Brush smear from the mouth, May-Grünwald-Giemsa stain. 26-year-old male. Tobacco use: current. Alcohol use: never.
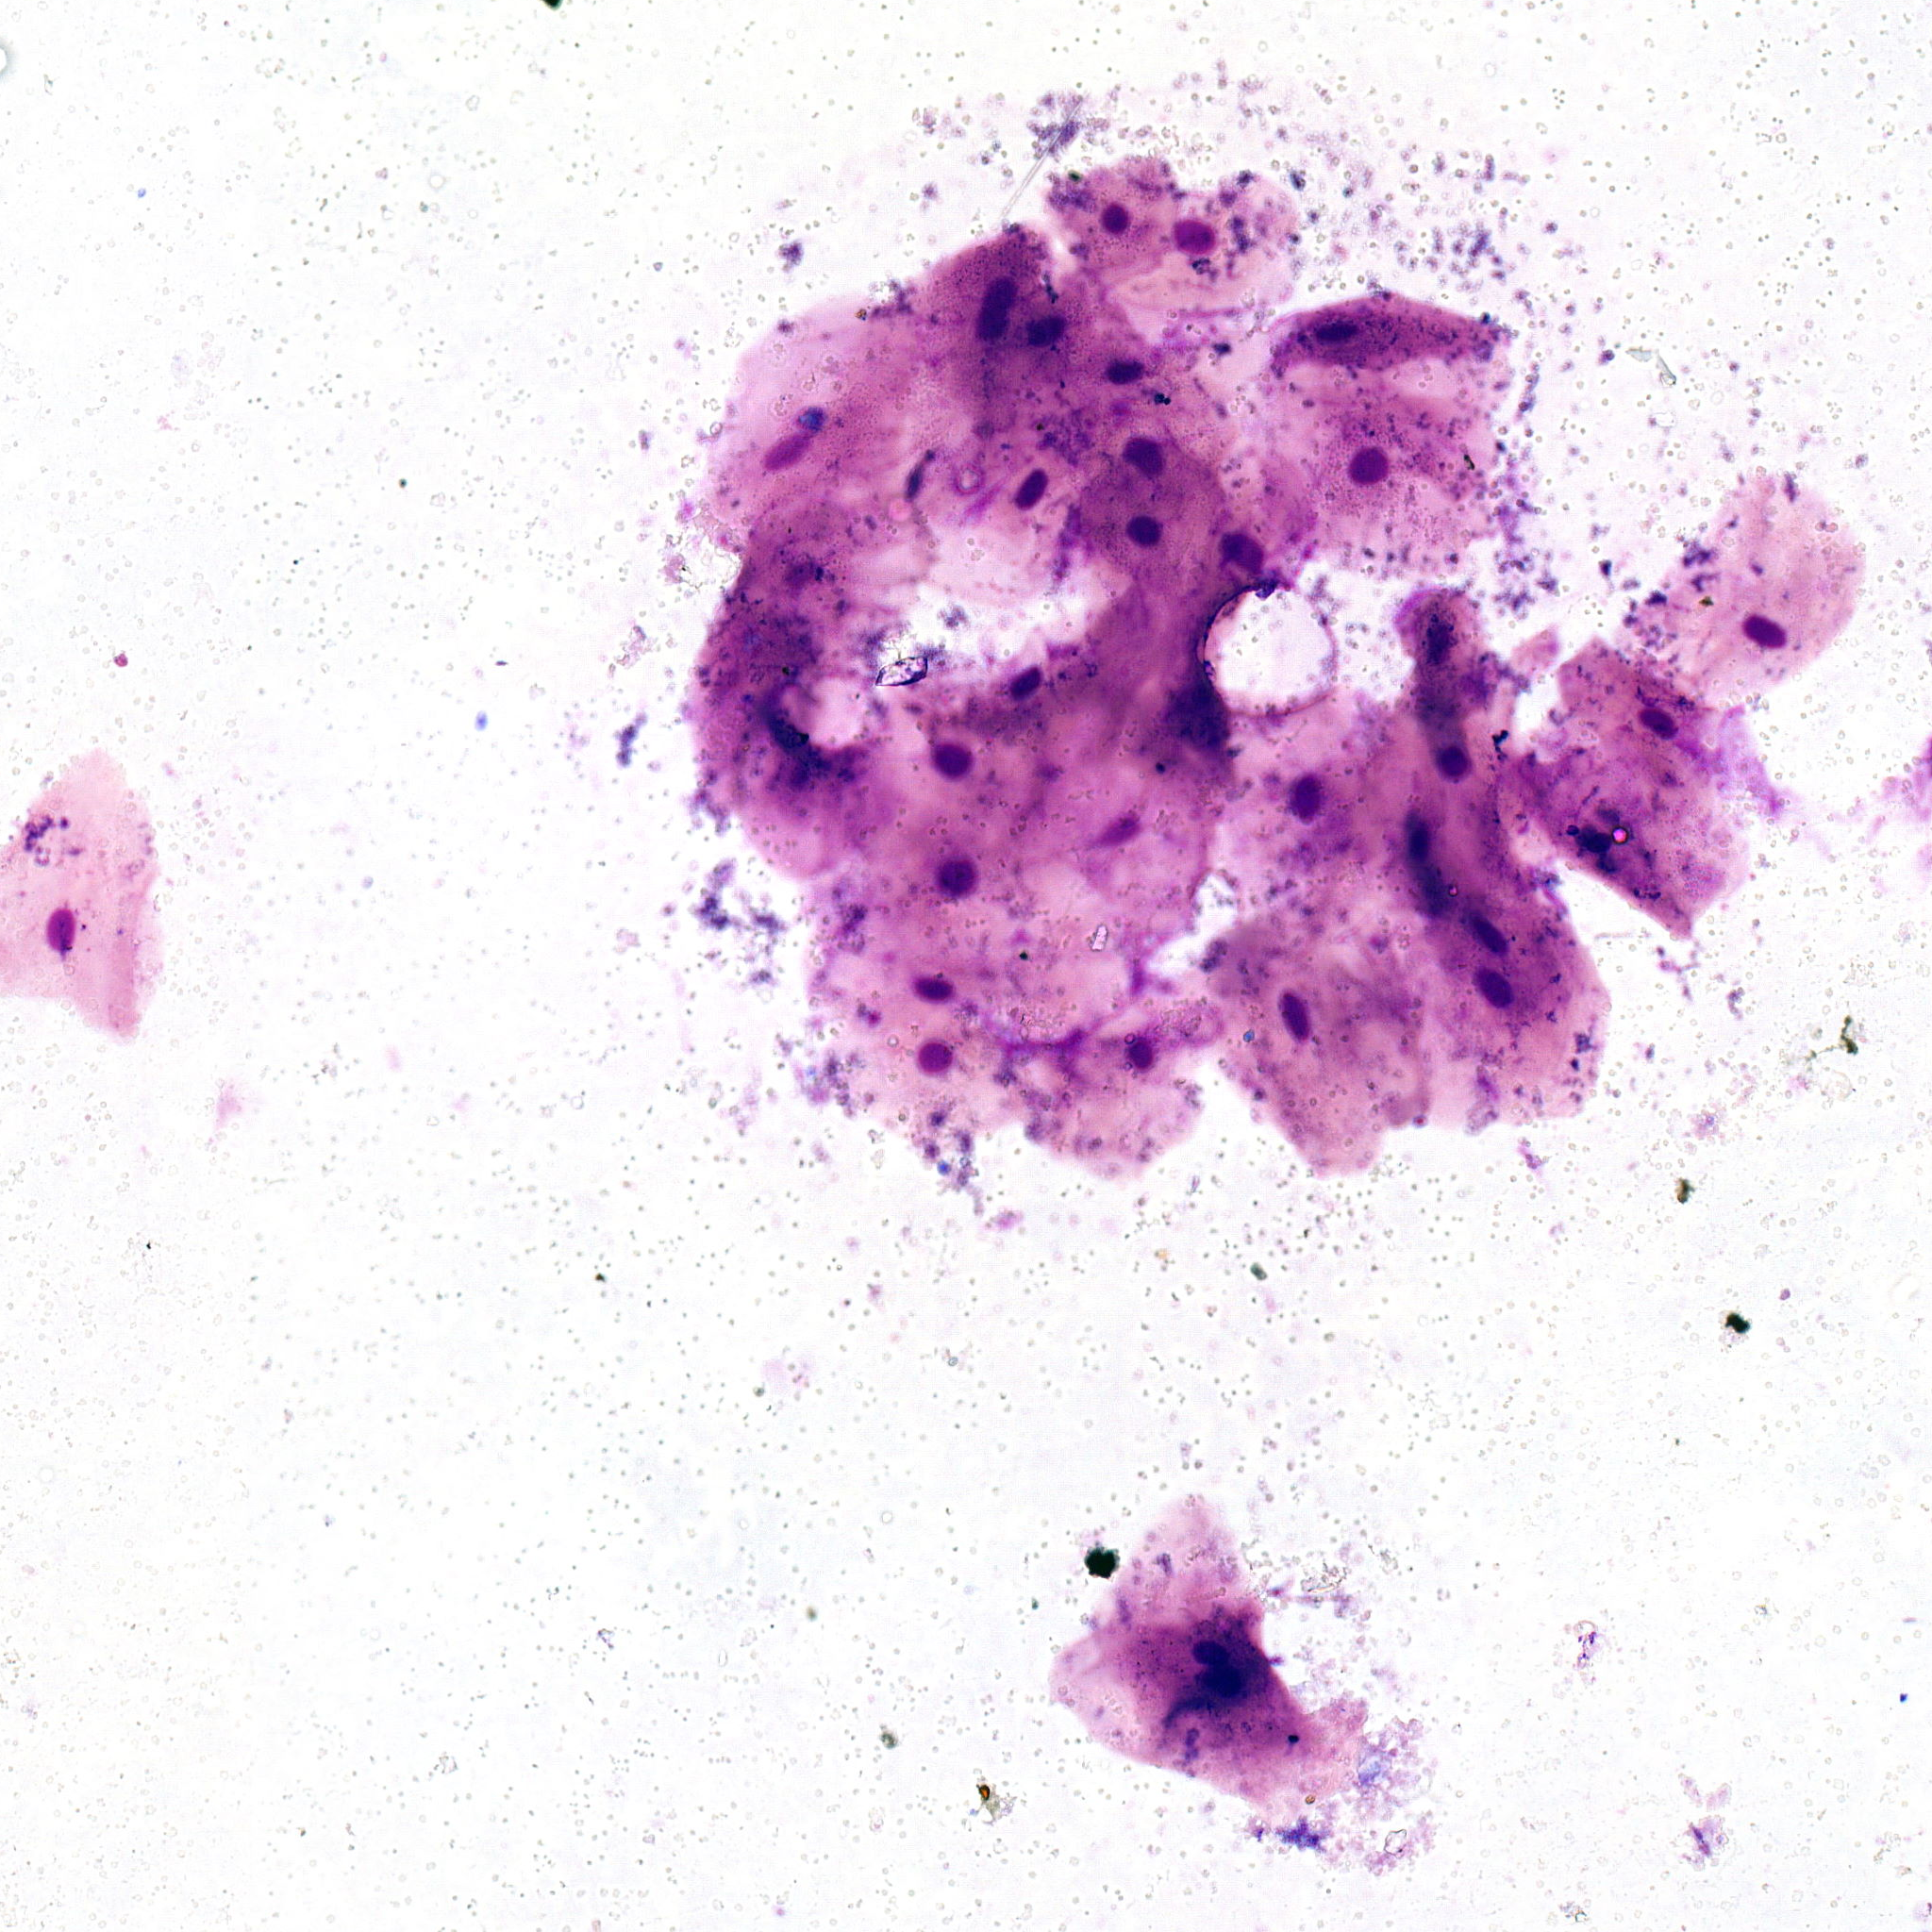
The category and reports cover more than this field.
Cytological category of the sample: I of IV, benign squamous cells without atypia.
Original report on the patient: Normal.
Later read of this slide: NILM.
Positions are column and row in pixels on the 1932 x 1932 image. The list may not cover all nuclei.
Nuclei: column 1115, row 218; column 1194, row 237; column 998, row 311; column 1046, row 331; column 1336, row 331; column 1124, row 371; column 788, row 452; column 1143, row 457; column 1368, row 466; column 1031, row 489; column 1144, row 531; column 1243, row 554; column 1765, row 631; column 1438, row 641; column 1025, row 683; column 1658, row 722; column 951, row 760; column 1452, row 762; column 1307, row 798; column 1599, row 843; column 957, row 878; column 62, row 931; column 933, row 988; column 1494, row 988; column 1295, row 1016; column 1140, row 1053; column 935, row 1057; column 1209, row 1651